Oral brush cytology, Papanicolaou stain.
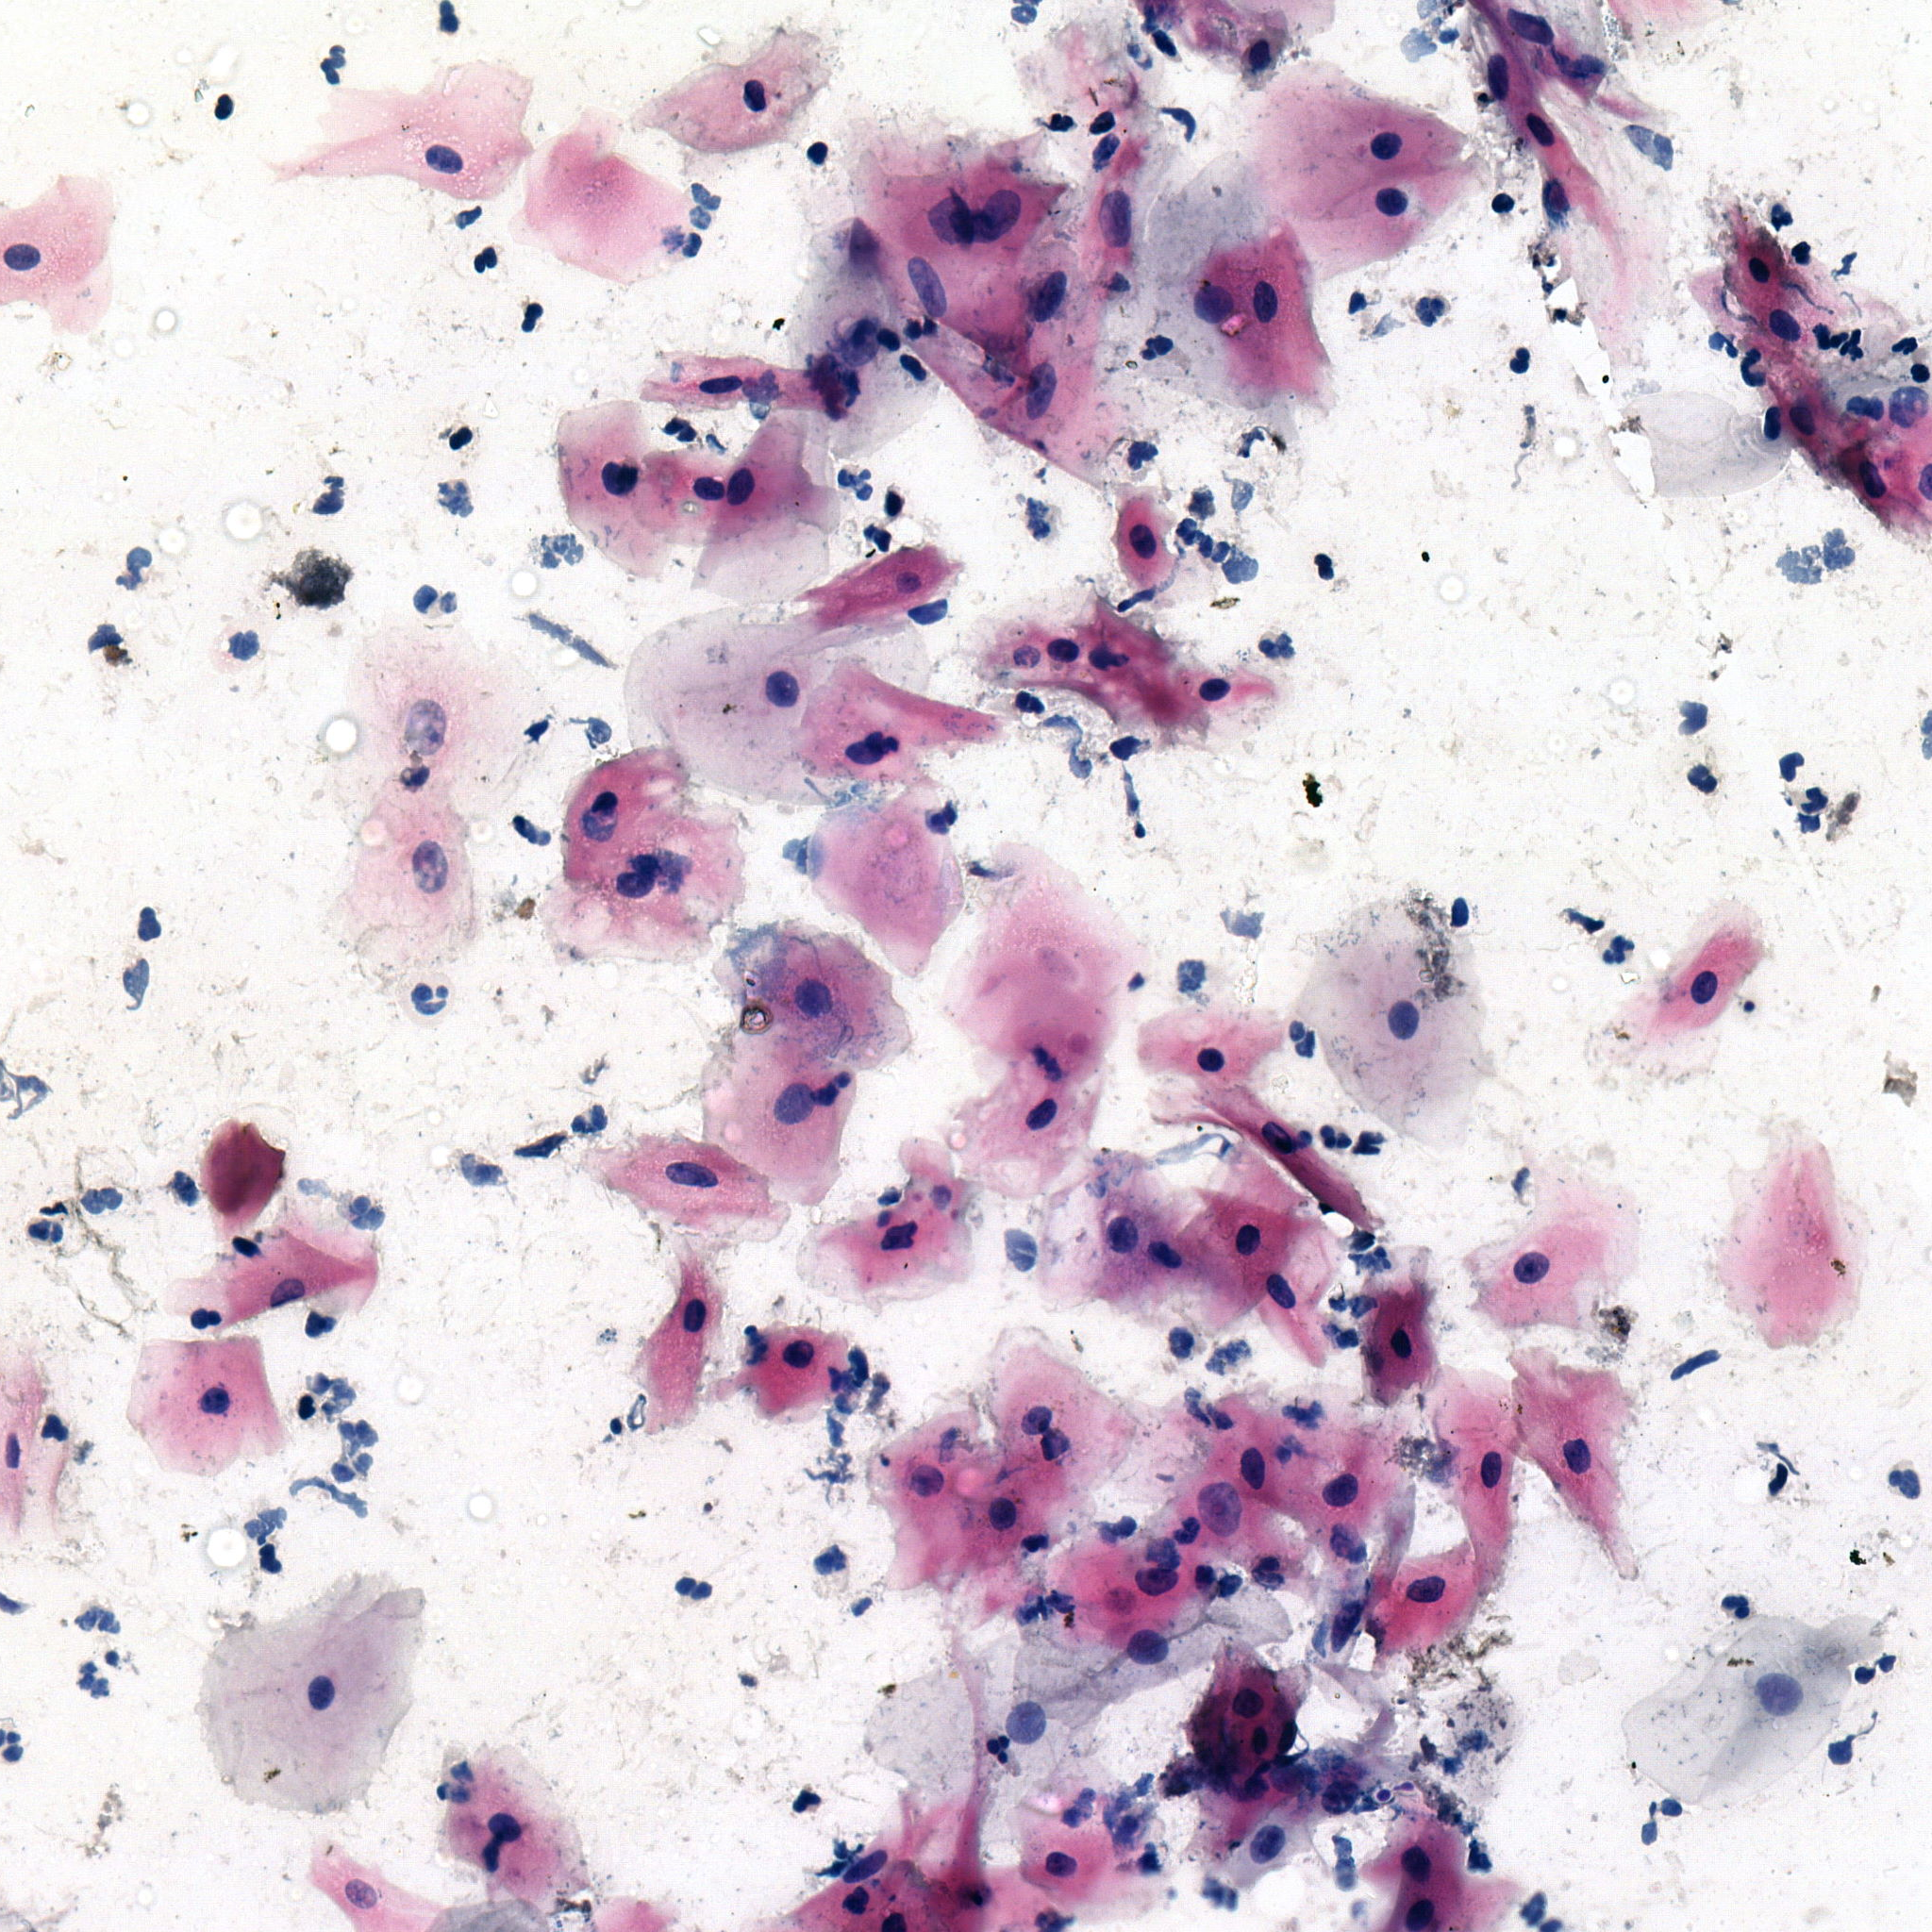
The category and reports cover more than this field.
Cytological category of the sample: II or III of IV, changes from mild to suspicious, short of a definite malignant diagnosis.
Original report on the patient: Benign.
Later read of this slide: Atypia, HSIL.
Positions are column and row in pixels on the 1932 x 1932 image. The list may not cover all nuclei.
Nuclei: column 755, row 96; column 1385, row 147; column 443, row 159; column 1391, row 202; column 1116, row 220; column 22, row 258; column 1760, row 268; column 927, row 290; column 1046, row 297; column 1265, row 302; column 1214, row 304; column 1782, row 325; column 860, row 343; column 1039, row 391; column 1802, row 419; column 613, row 479; column 741, row 487; column 709, row 489; column 1143, row 541; column 1063, row 651; column 1214, row 689; column 782, row 690; column 426, row 728; column 430, row 866; column 635, row 885; column 1704, row 987; column 813, row 999; column 1403, row 1020; column 1211, row 1060; column 793, row 1104; column 1042, row 1114; column 693, row 1175; column 1123, row 1235; column 1248, row 1239; column 1166, row 1255; column 1531, row 1269; column 1280, row 1291; column 287, row 1292; column 695, row 1316; column 1401, row 1343; column 798, row 1354; column 215, row 1399; column 1035, row 1421; column 1578, row 1456; column 1252, row 1468; column 1491, row 1471; column 928, row 1481; column 1340, row 1490; column 1218, row 1509; column 1003, row 1513; column 1426, row 1589; column 1148, row 1648; column 321, row 1693; column 1779, row 1694; column 1024, row 1723; column 504, row 1829; column 1267, row 1844; column 1062, row 1864; column 1417, row 1865; column 361, row 1893; column 1420, row 1917